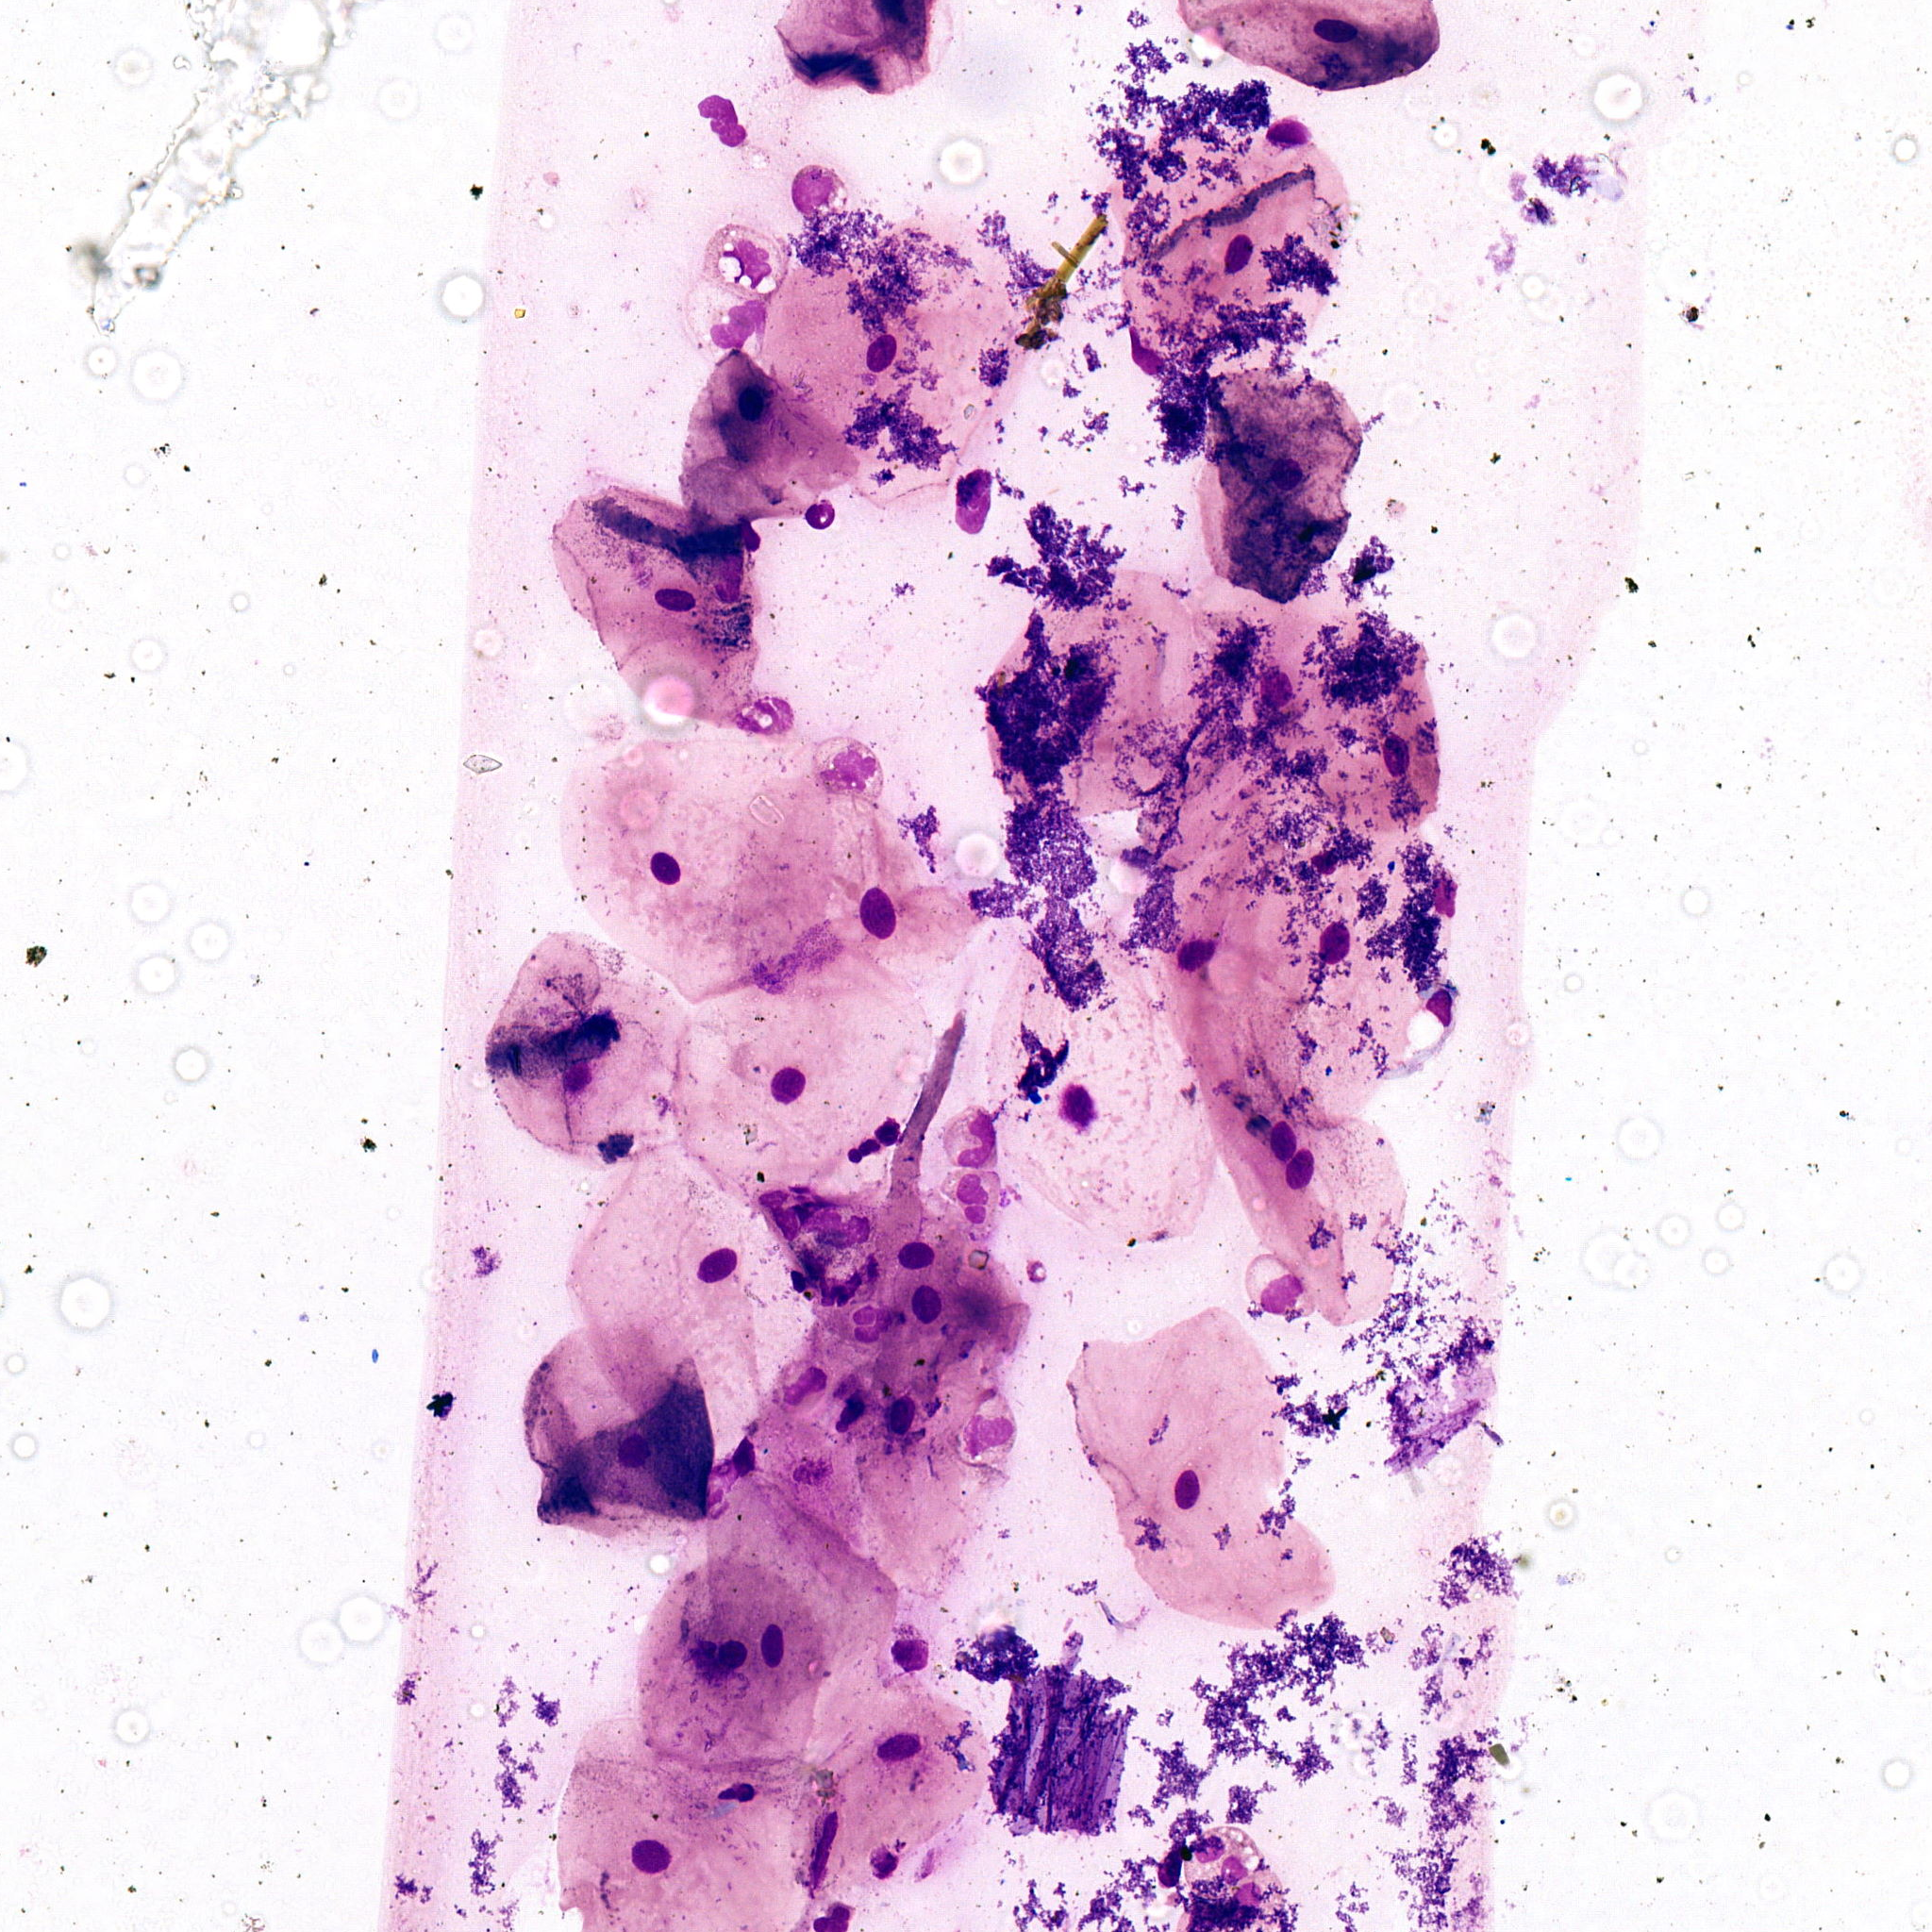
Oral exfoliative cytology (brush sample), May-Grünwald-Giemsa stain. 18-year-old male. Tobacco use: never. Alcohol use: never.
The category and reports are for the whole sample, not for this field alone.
The sample was graded category I on a scale from I to IV: normal or benign squamous epithelial cells, no cytological atypia.
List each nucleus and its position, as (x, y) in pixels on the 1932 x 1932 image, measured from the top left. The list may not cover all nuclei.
Nuclei: (1335, 31); (1238, 253); (881, 353); (751, 402); (1287, 472); (675, 600); (1277, 688); (1395, 754); (665, 868); (877, 912); (1333, 941); (1196, 955); (788, 1085); (1077, 1108); (1283, 1141); (1300, 1168); (915, 1255); (717, 1265); (926, 1304); (901, 1415); (634, 1451); (1187, 1489); (772, 1645); (898, 1747); (651, 1856)
First report, for the patient: Normal.
Second report, for this slide: NILM.